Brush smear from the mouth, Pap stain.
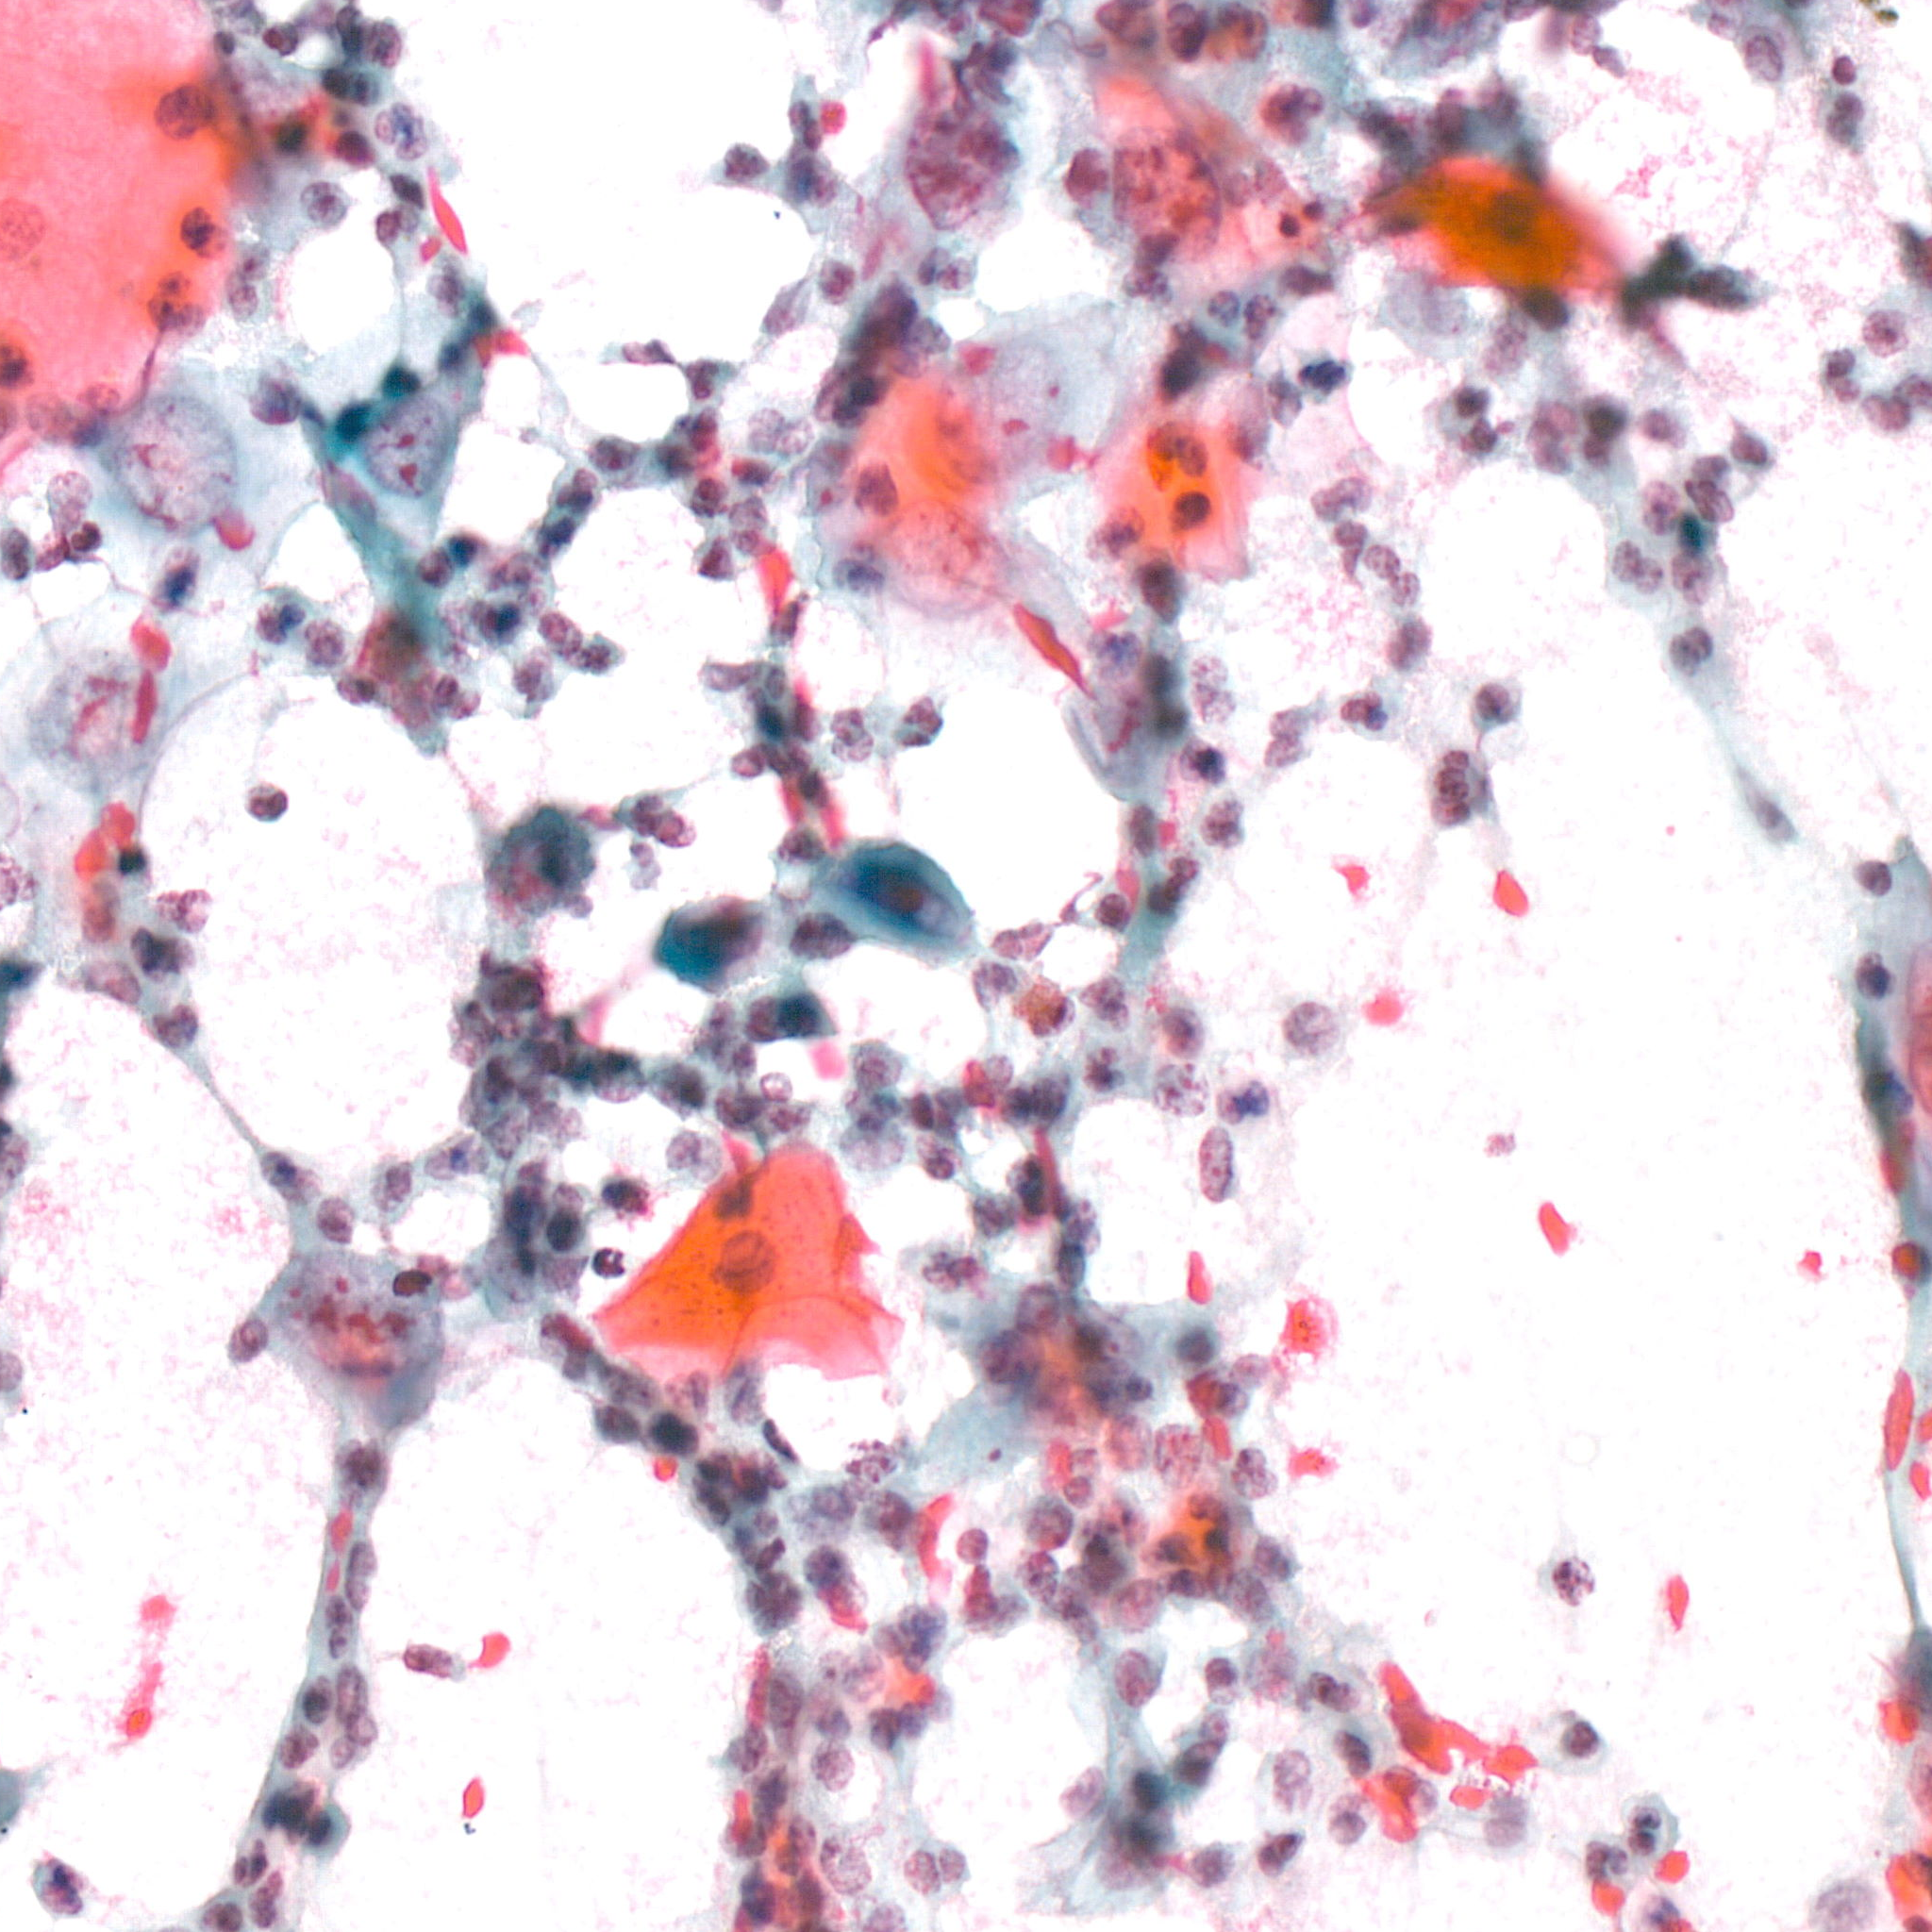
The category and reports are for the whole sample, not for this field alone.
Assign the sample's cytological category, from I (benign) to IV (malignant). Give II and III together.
Category IV: malignant cells.
Patient's initial cytology report: Squamous cell carcinoma.
Review of this slide: Cell scant, binucleation, crumpled chromatin visible; SCC.
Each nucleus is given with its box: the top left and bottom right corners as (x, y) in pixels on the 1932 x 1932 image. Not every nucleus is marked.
Nuclei: (1109, 127), (1221, 261); (1487, 193), (1531, 239); (0, 197), (46, 259); (366, 395), (444, 492); (111, 394), (234, 527); (854, 462), (899, 516); (1173, 491), (1211, 528); (721, 1232), (780, 1289)